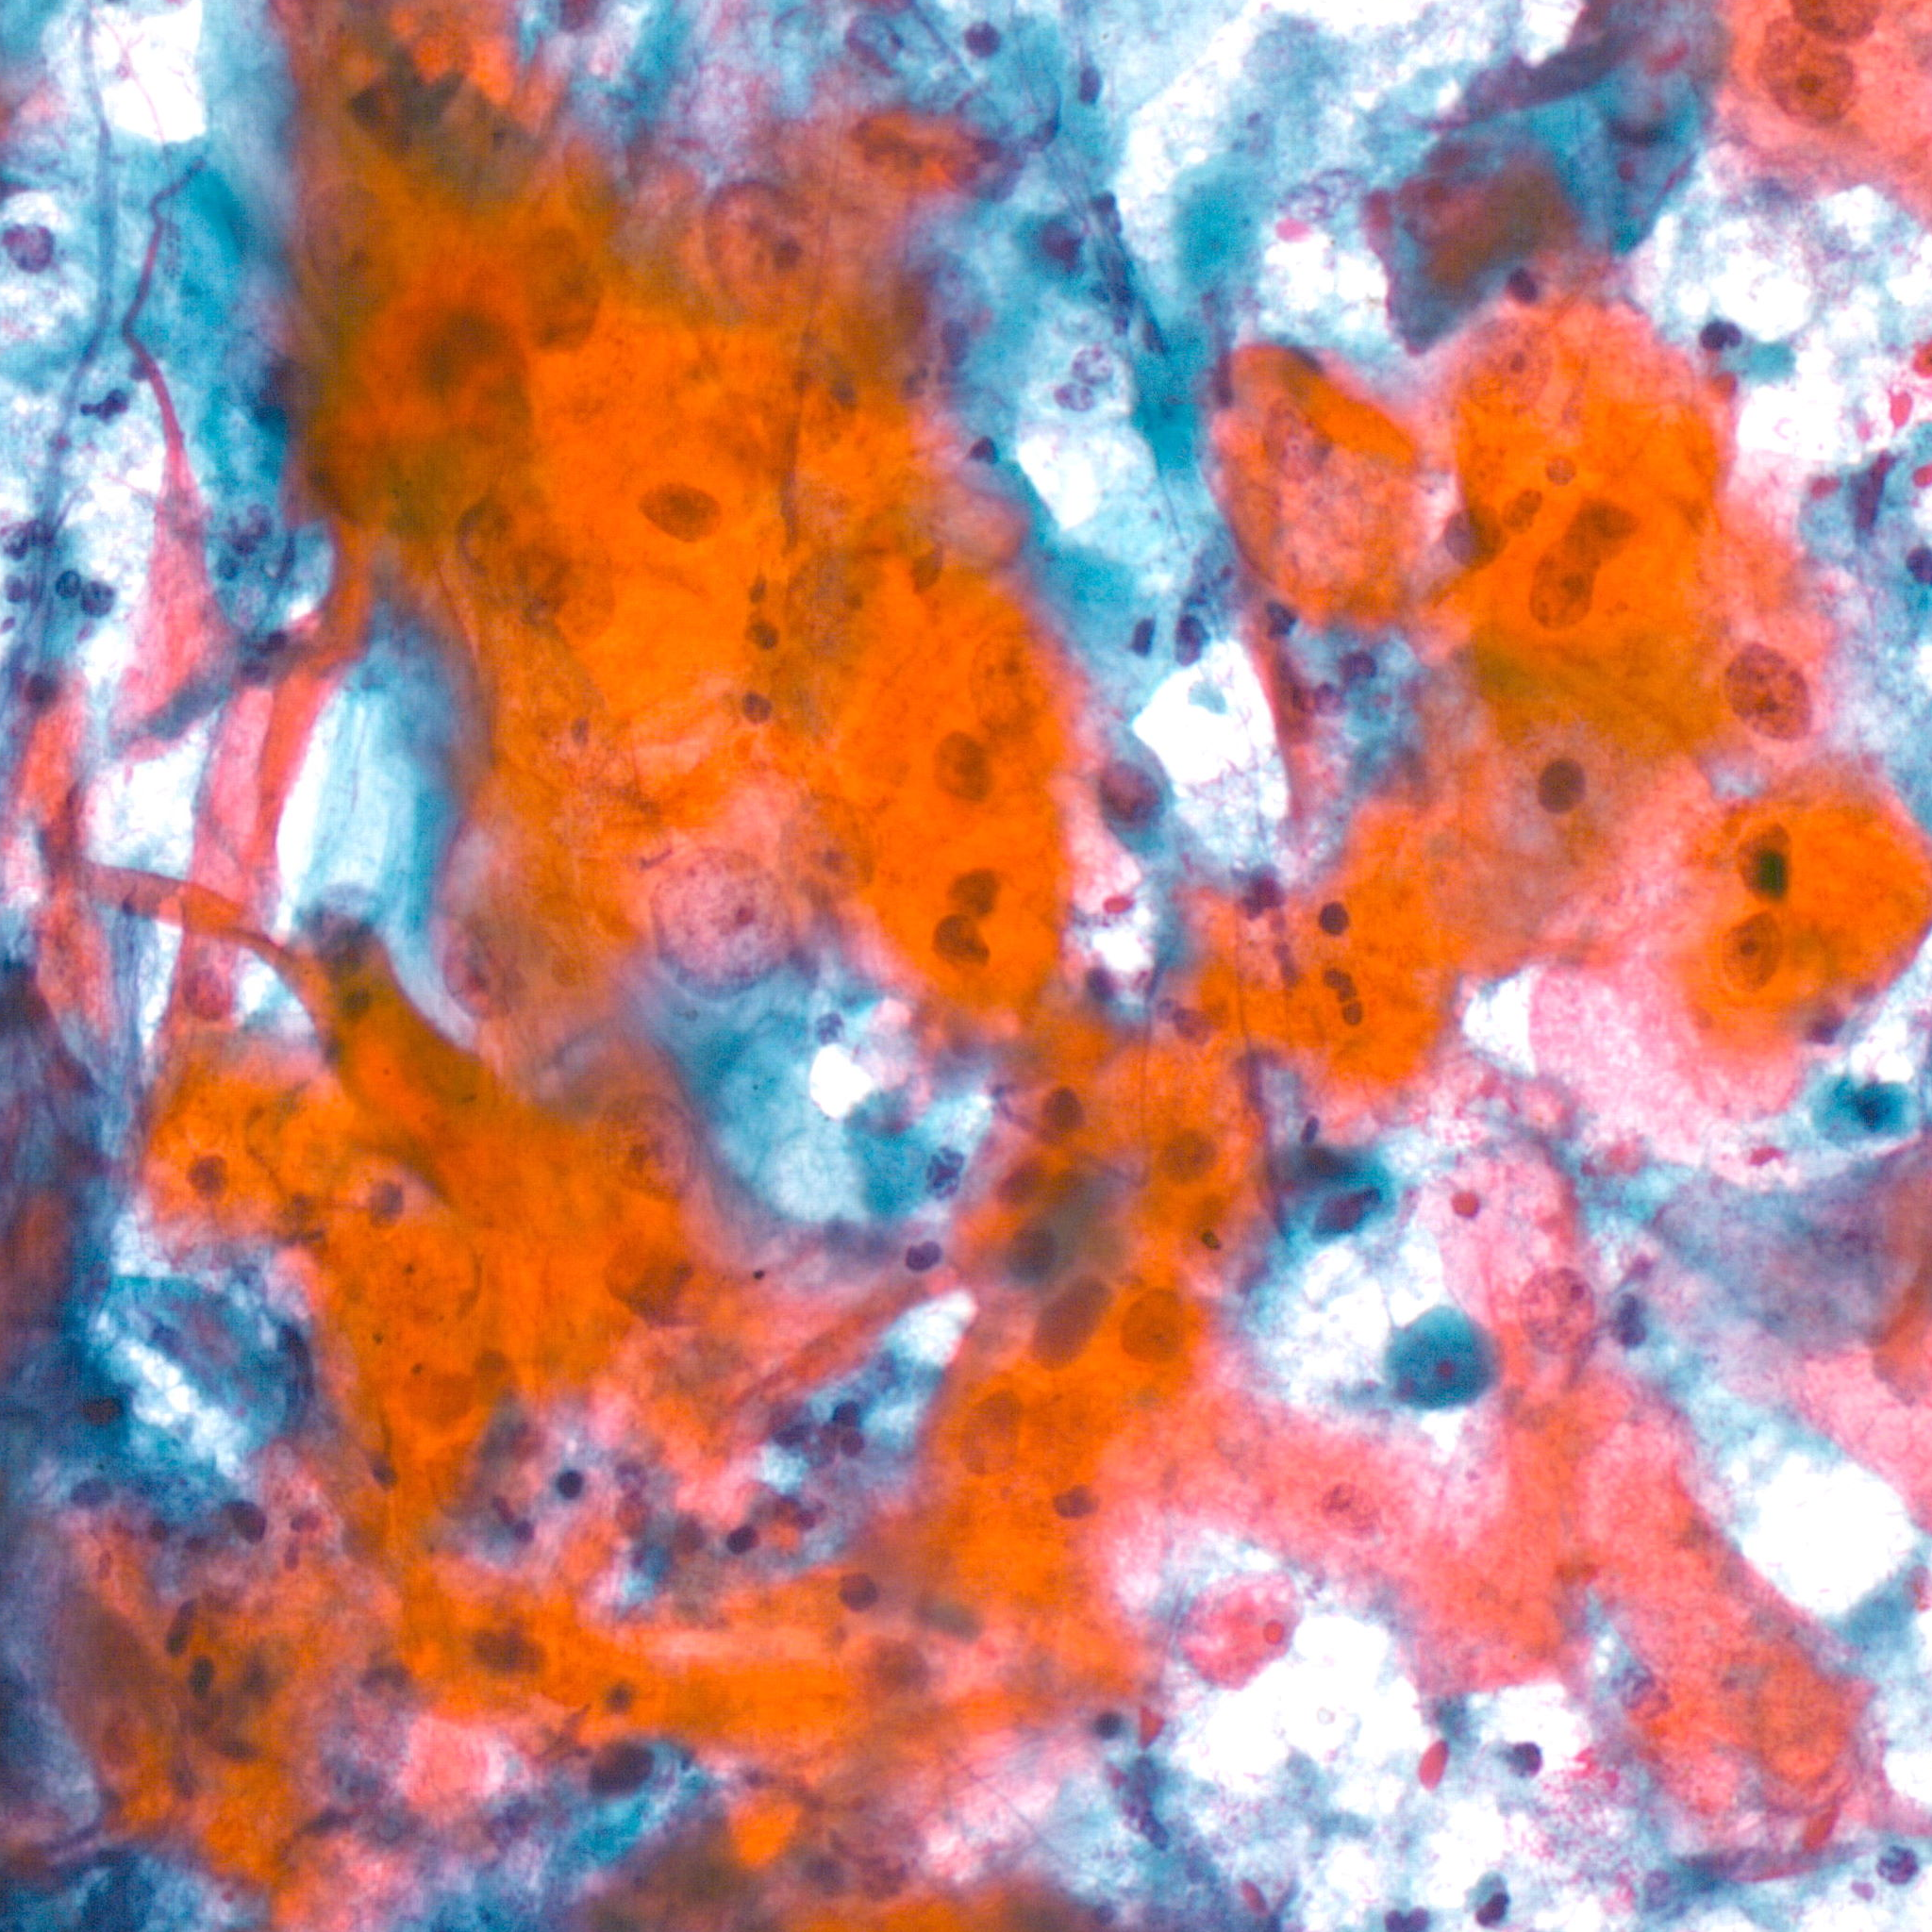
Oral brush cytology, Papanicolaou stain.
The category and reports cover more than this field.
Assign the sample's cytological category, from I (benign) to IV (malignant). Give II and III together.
Category IV: malignant cells.
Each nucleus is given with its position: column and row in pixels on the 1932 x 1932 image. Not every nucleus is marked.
Nuclei: column 1833, row 22; column 1809, row 75; column 770, row 249; column 562, row 289; column 1506, row 368; column 1294, row 439; column 680, row 513; column 1561, row 583; column 1768, row 692; column 963, row 767; column 1130, row 794; column 826, row 848; column 719, row 922; column 1751, row 951; column 478, row 974; column 649, row 1147; column 1557, row 1308; column 1153, row 1325; column 1070, row 1327; column 991, row 1433
Patient's initial cytology report: Squamous cell carcinoma.
Review of this slide: Malignant and atypia cells are seen; SCC.